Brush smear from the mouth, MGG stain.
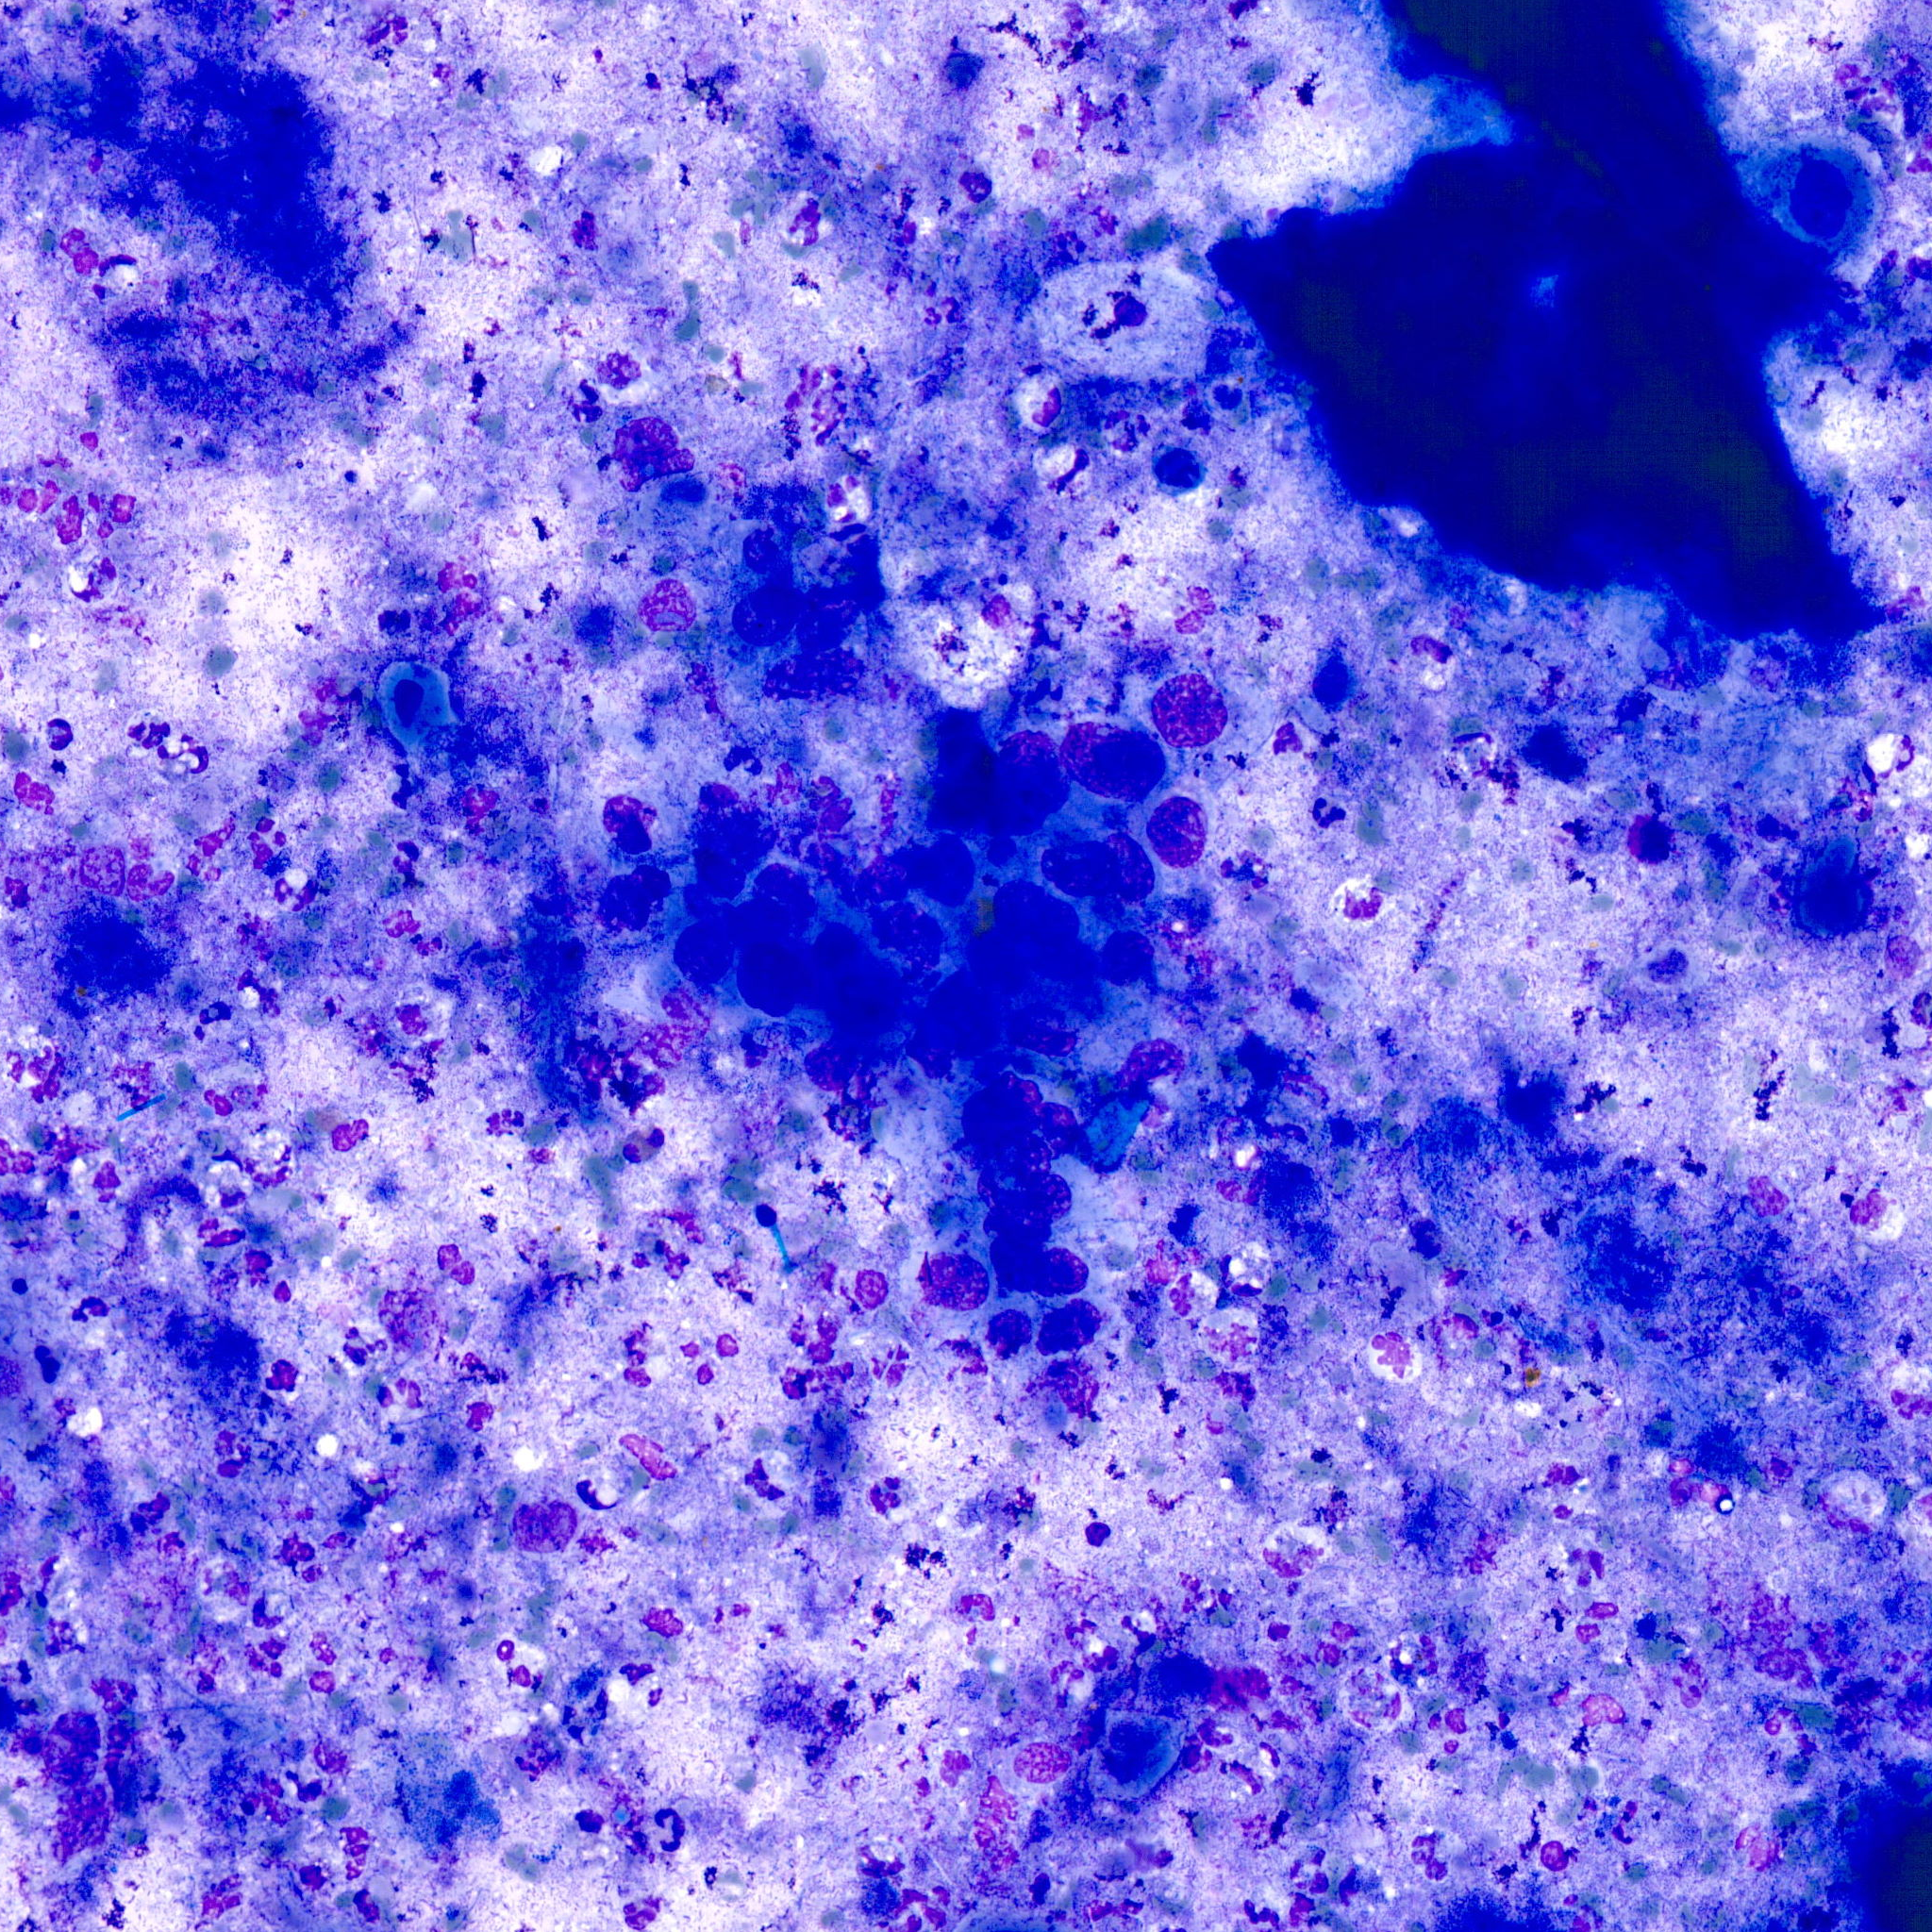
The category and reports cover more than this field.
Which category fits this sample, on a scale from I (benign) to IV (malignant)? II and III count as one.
Category II or III: changes from mild to suspicious, short of a definite malignant diagnosis.
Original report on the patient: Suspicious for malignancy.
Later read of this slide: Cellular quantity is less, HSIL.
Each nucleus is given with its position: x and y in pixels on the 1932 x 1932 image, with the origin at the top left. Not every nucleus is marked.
Nuclei: x=1243, y=9; x=1820, y=202; x=669, y=606; x=408, y=703; x=1189, y=711; x=1177, y=832; x=1001, y=851; x=1154, y=1060; x=1067, y=1270; x=954, y=1280; x=545, y=1526; x=73, y=1748; x=1042, y=1763